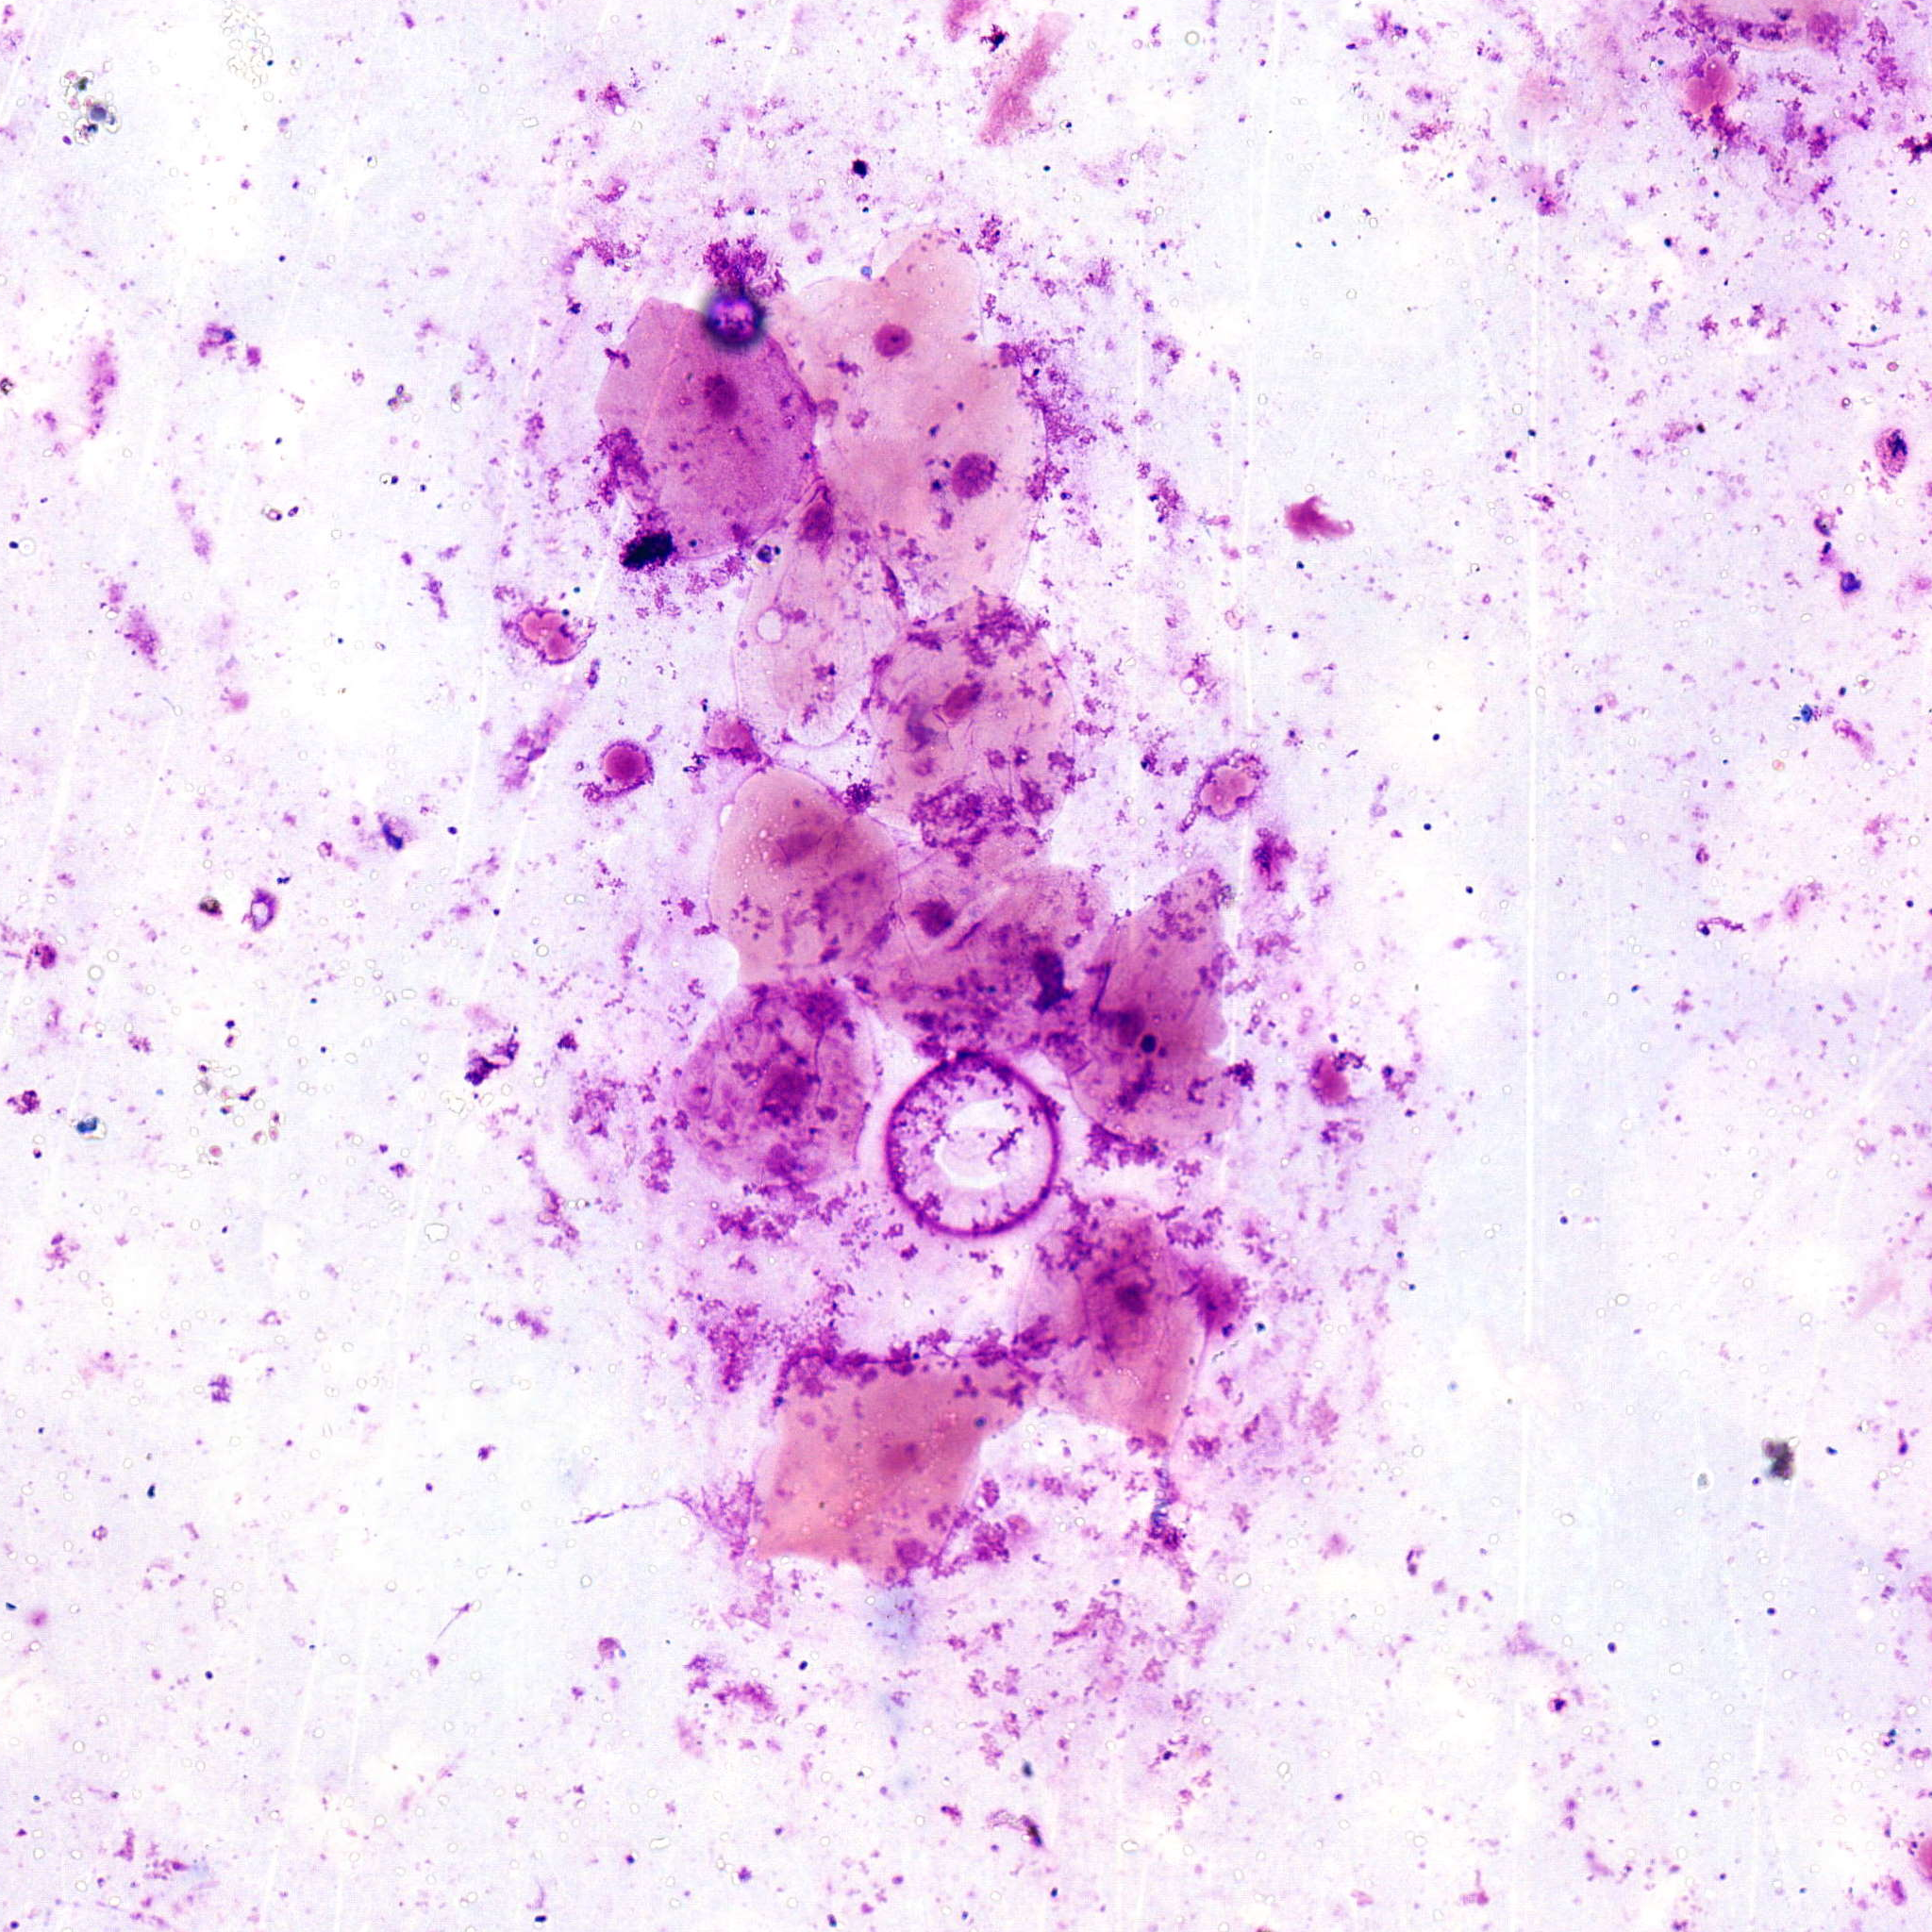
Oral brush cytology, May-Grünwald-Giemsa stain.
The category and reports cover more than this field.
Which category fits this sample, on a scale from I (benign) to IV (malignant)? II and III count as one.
Category I: normal or benign squamous epithelial cells, no cytological atypia.
Patient's initial cytology report: Normal.
Review of this slide: Normal.
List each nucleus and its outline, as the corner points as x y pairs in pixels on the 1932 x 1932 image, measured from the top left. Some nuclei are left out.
Nucleus at [872 337 874 349 881 356 898 355 908 348 912 341 911 334 908 328 891 323 881 325]
Nucleus at [703 388 705 409 711 418 712 423 720 423 721 421 722 423 729 423 739 408 739 392 733 378 724 375 719 371 713 371 705 376]
Nucleus at [949 477 951 490 957 496 958 501 961 502 963 499 983 495 985 491 990 490 998 481 998 467 996 461 992 460 988 454 964 454 951 467]
Nucleus at [943 703 943 714 952 723 956 719 964 717 979 702 983 690 982 682 974 680 966 681 952 687]
Nucleus at [769 859 770 871 777 872 821 846 823 838 813 830 805 830 784 837 777 842]
Nucleus at [909 911 914 926 922 930 924 935 931 937 939 936 939 934 953 927 955 919 958 914 958 910 943 898 928 898 922 902 916 902]
Nucleus at [1119 1025 1120 1043 1124 1047 1132 1046 1140 1037 1146 1023 1144 1008 1133 1000 1124 1003]
Nucleus at [758 1097 758 1112 764 1118 774 1122 791 1121 811 1093 811 1075 805 1068 798 1068 796 1066 776 1068 761 1086]
Nucleus at [1115 1290 1116 1302 1124 1309 1141 1316 1146 1314 1148 1304 1139 1291 1128 1286]